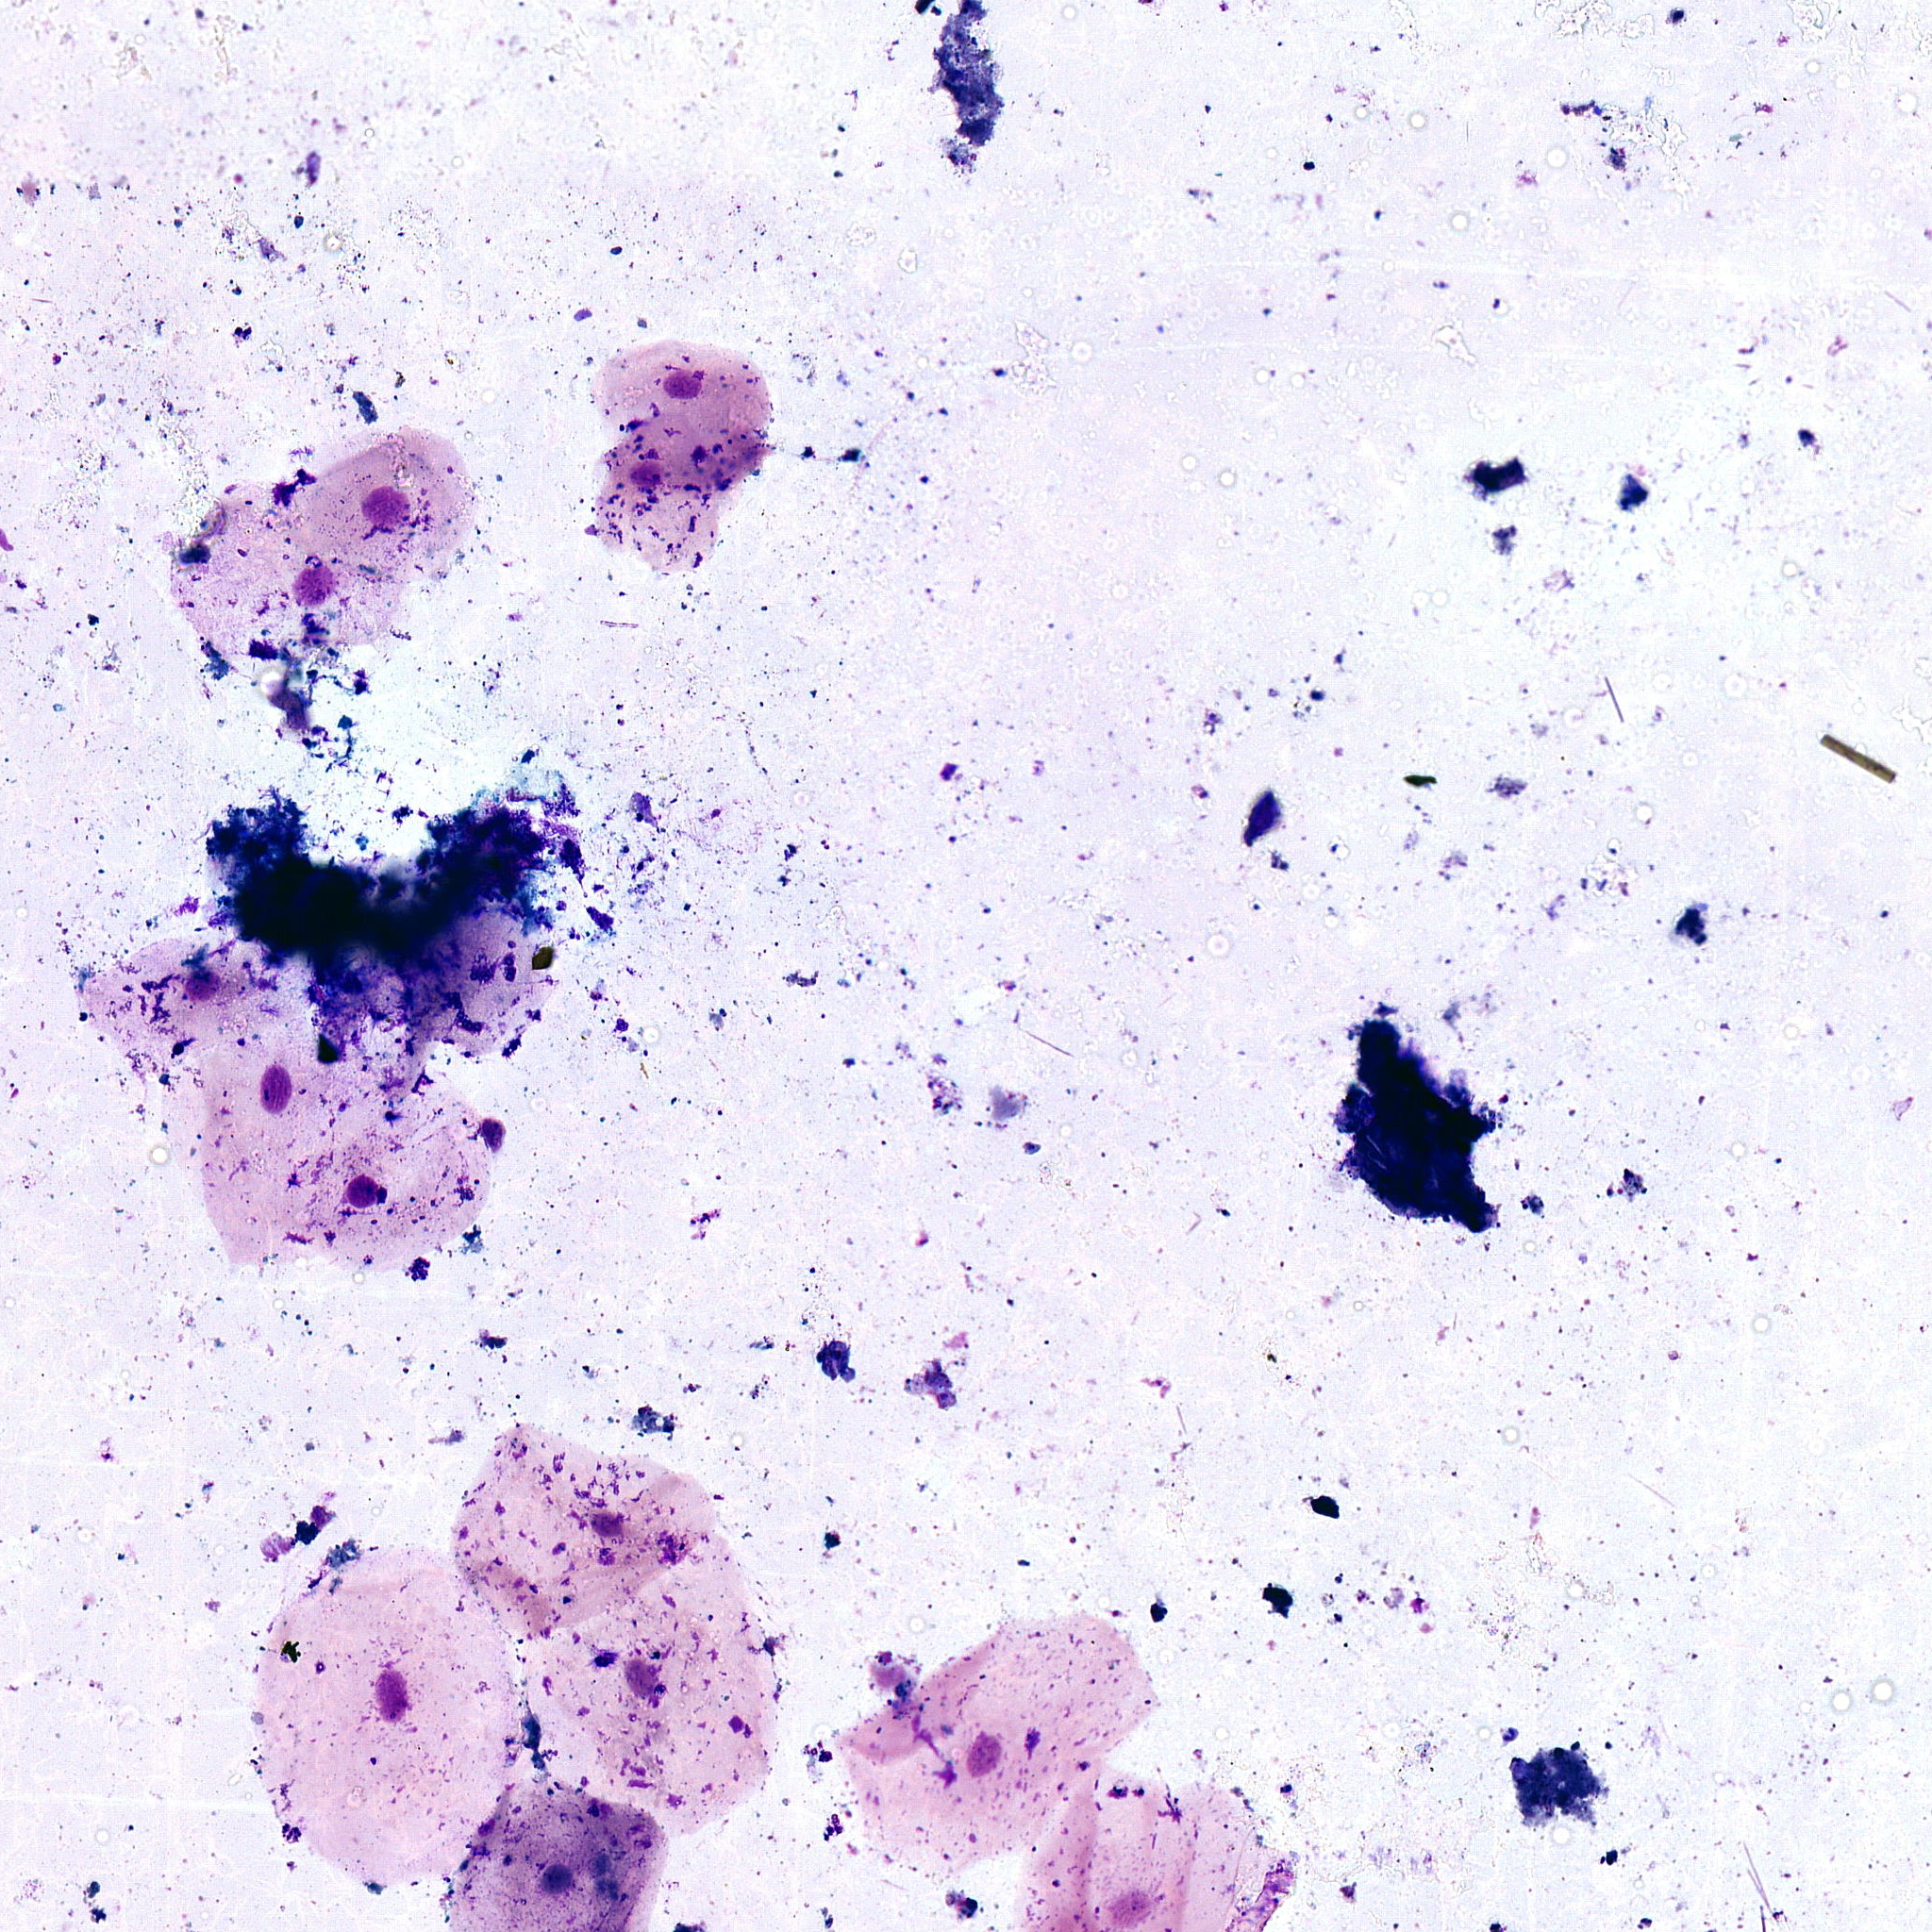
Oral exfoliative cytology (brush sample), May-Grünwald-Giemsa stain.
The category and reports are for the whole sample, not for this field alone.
Cytological category of the sample: I of IV, benign squamous cells without atypia.
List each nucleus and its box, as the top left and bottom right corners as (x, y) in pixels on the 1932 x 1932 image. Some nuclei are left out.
Nuclei: (665, 371), (704, 399); (629, 459), (662, 488); (362, 488), (408, 526); (293, 564), (334, 607); (186, 968), (220, 1002); (260, 1065), (291, 1114); (347, 1175), (377, 1209); (590, 1512), (623, 1536); (625, 1659), (656, 1701); (375, 1667), (408, 1722); (969, 1732), (1000, 1779); (541, 1864), (573, 1894); (1107, 1890), (1151, 1932)
Original report on the patient: Normal.
Later read of this slide: NILM.